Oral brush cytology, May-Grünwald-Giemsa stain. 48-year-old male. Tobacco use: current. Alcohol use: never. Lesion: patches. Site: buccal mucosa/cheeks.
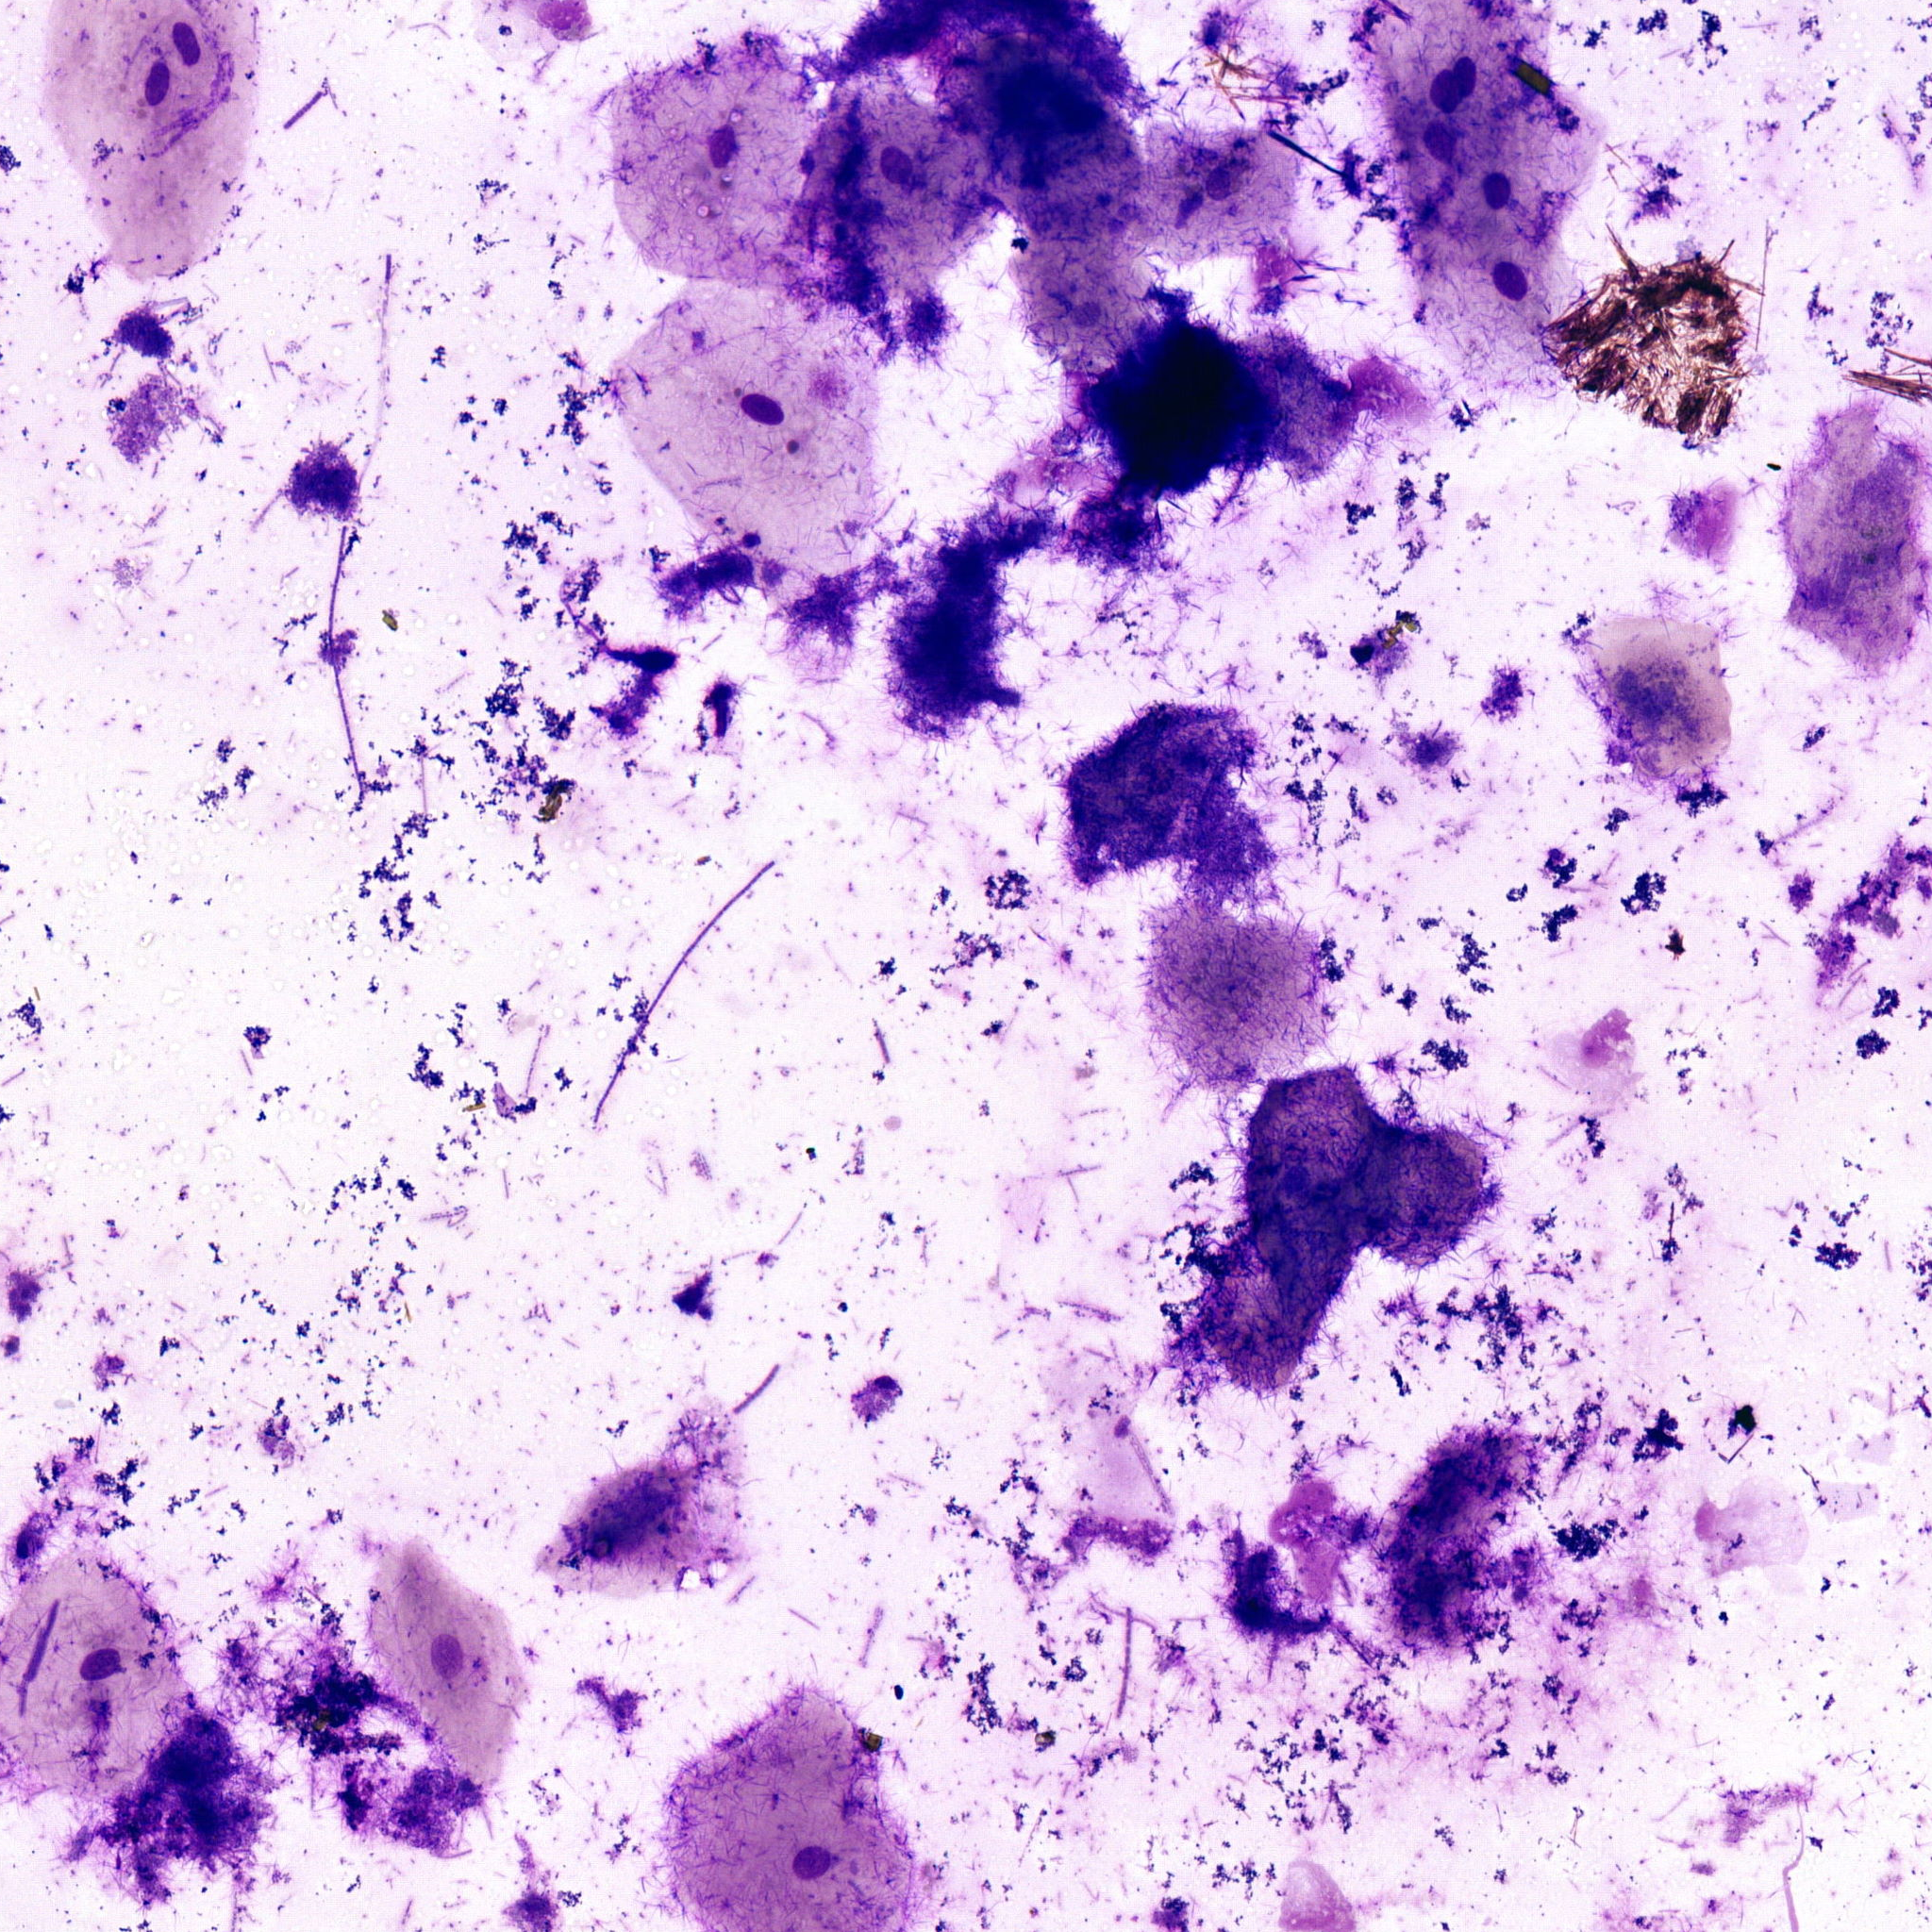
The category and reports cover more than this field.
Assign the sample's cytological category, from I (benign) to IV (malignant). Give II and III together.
Category I: normal or benign squamous epithelial cells, no cytological atypia.
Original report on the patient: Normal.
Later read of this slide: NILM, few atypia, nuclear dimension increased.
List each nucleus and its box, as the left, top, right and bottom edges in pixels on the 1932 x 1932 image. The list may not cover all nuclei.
Nuclei: left=172, top=22, right=200, bottom=65; left=143, top=59, right=171, bottom=107; left=1431, top=71, right=1457, bottom=114; left=1425, top=122, right=1455, bottom=160; left=707, top=124, right=739, bottom=169; left=879, top=146, right=916, bottom=188; left=1204, top=168, right=1230, bottom=201; left=1483, top=175, right=1508, bottom=208; left=1491, top=260, right=1528, bottom=301; left=739, top=392, right=784, bottom=425; left=430, top=1634, right=465, bottom=1682; left=78, top=1647, right=123, bottom=1681; left=791, top=1846, right=831, bottom=1880